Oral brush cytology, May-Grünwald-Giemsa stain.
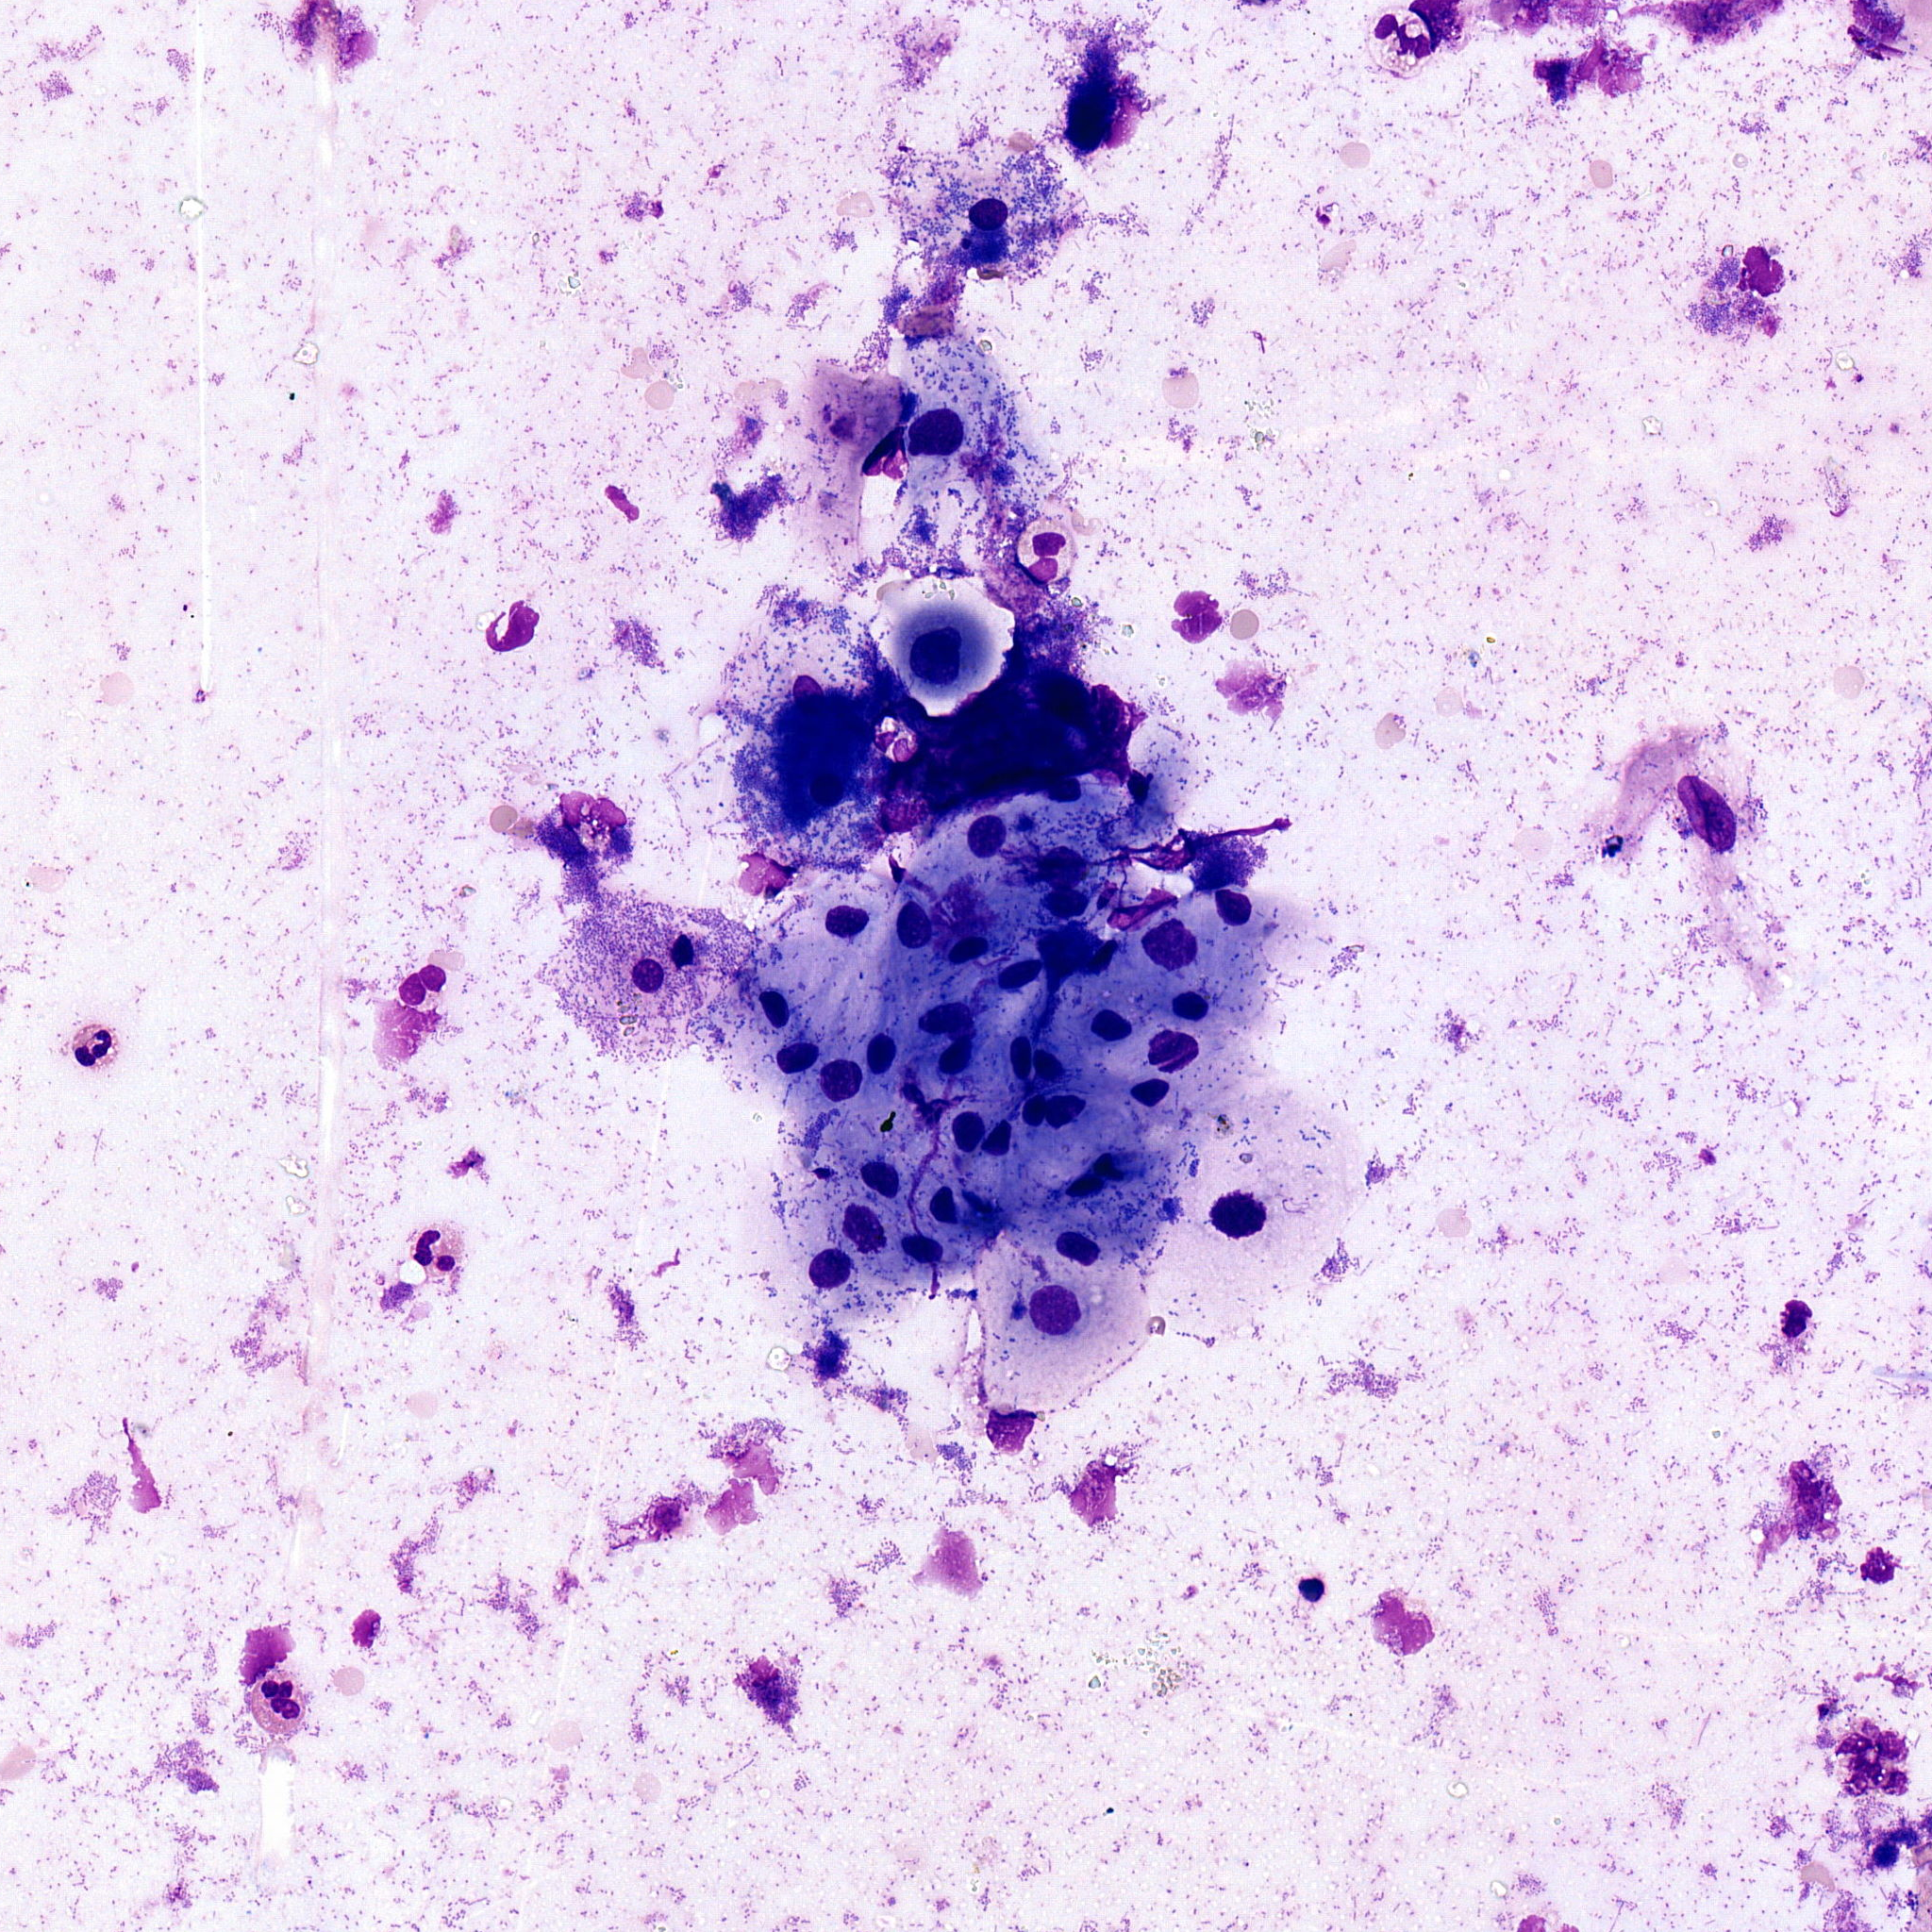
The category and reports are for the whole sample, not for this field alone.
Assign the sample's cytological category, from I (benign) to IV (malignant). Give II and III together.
Category II or III: changes from mild to suspicious, short of a definite malignant diagnosis.
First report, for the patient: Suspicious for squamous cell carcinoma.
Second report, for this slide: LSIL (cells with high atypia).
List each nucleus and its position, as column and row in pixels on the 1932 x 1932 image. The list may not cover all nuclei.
Nuclei: column 988, row 213; column 936, row 431; column 935, row 657; column 827, row 791; column 985, row 835; column 1060, row 867; column 1231, row 906; column 846, row 921; column 913, row 924; column 1168, row 943; column 967, row 949; column 1020, row 974; column 647, row 975; column 1189, row 1005; column 774, row 1010; column 1110, row 1024; column 1174, row 1051; column 880, row 1052; column 796, row 1057; column 1020, row 1058; column 840, row 1079; column 1149, row 1092; column 1065, row 1111; column 968, row 1132; column 879, row 1179; column 1238, row 1215; column 865, row 1227; column 1077, row 1248; column 922, row 1249; column 830, row 1268; column 1052, row 1309